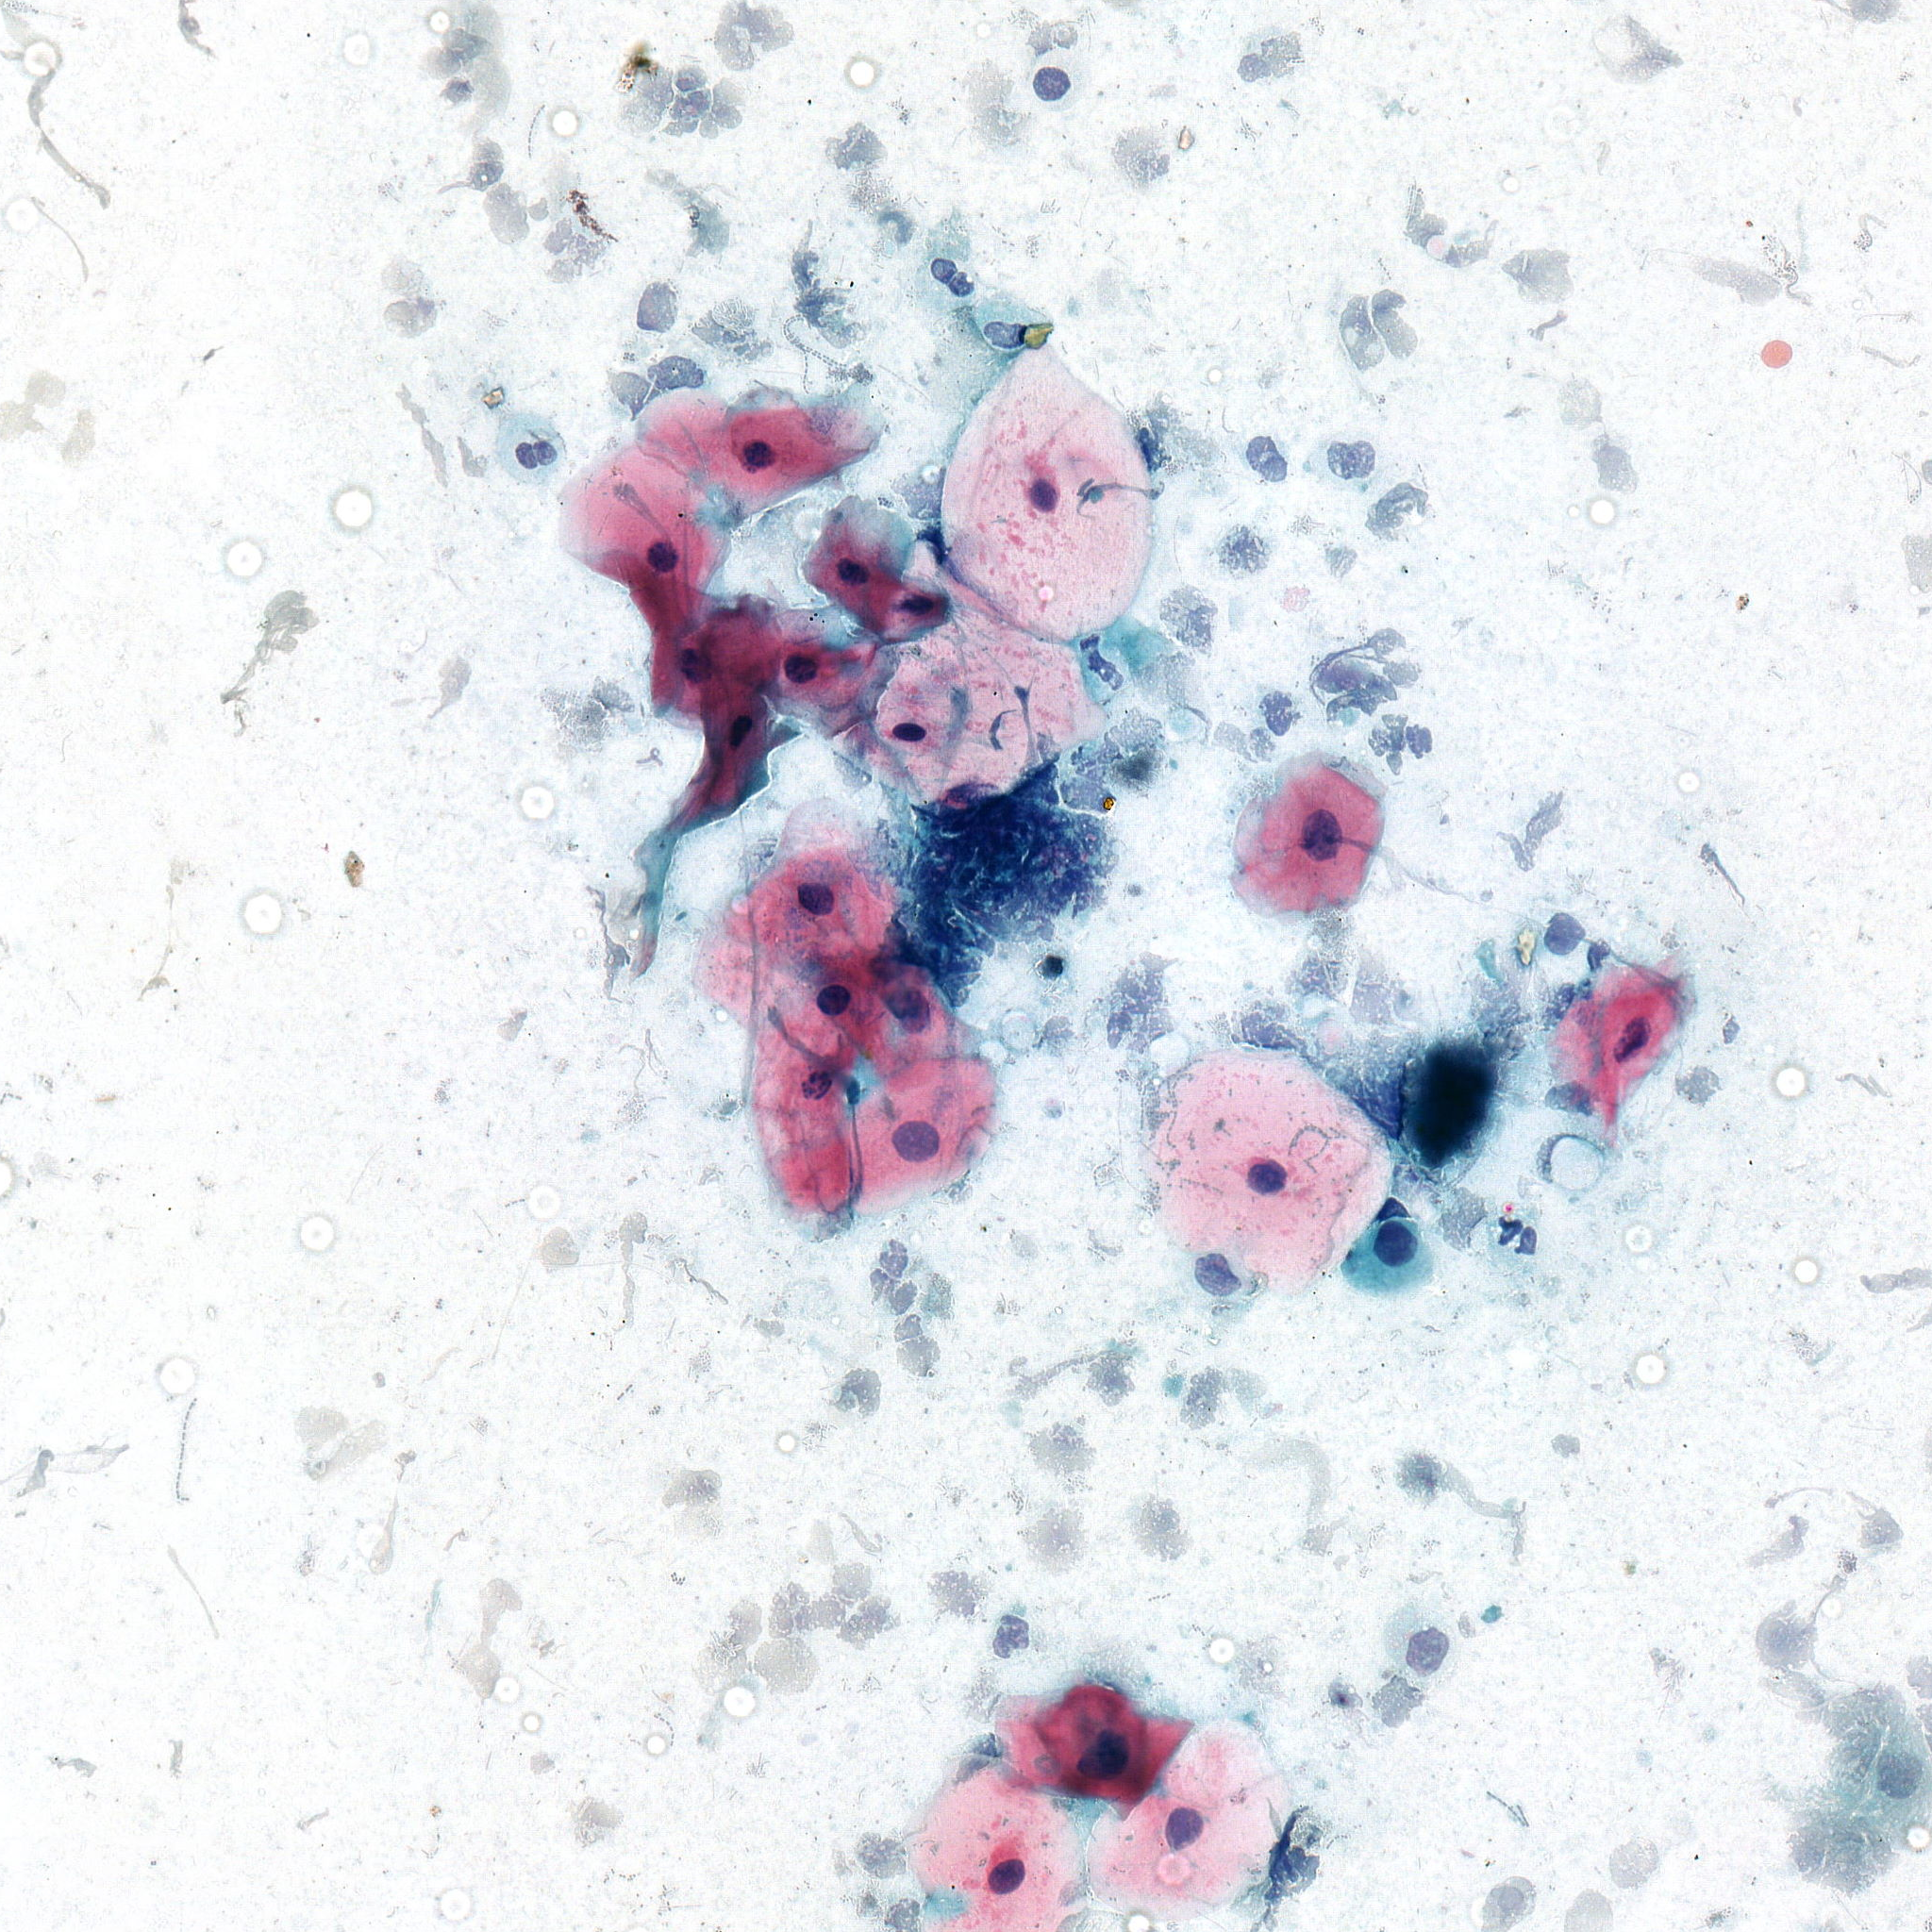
Brush smear from the mouth, Papanicolaou stain.
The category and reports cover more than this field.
Sample category II or III (scale I to IV): mild changes up to atypical or suspicious cells, not definitely malignant.
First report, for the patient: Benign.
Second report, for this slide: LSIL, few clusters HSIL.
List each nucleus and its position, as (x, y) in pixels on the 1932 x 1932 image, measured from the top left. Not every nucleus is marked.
Nuclei: (759, 458); (1043, 494); (662, 557); (853, 573); (915, 606); (696, 667); (800, 668); (741, 731); (909, 732); (1322, 834); (815, 899); (833, 1000); (907, 1009); (1631, 1040); (915, 1141); (1267, 1177); (1395, 1242); (1103, 1755); (1183, 1829); (1006, 1876)